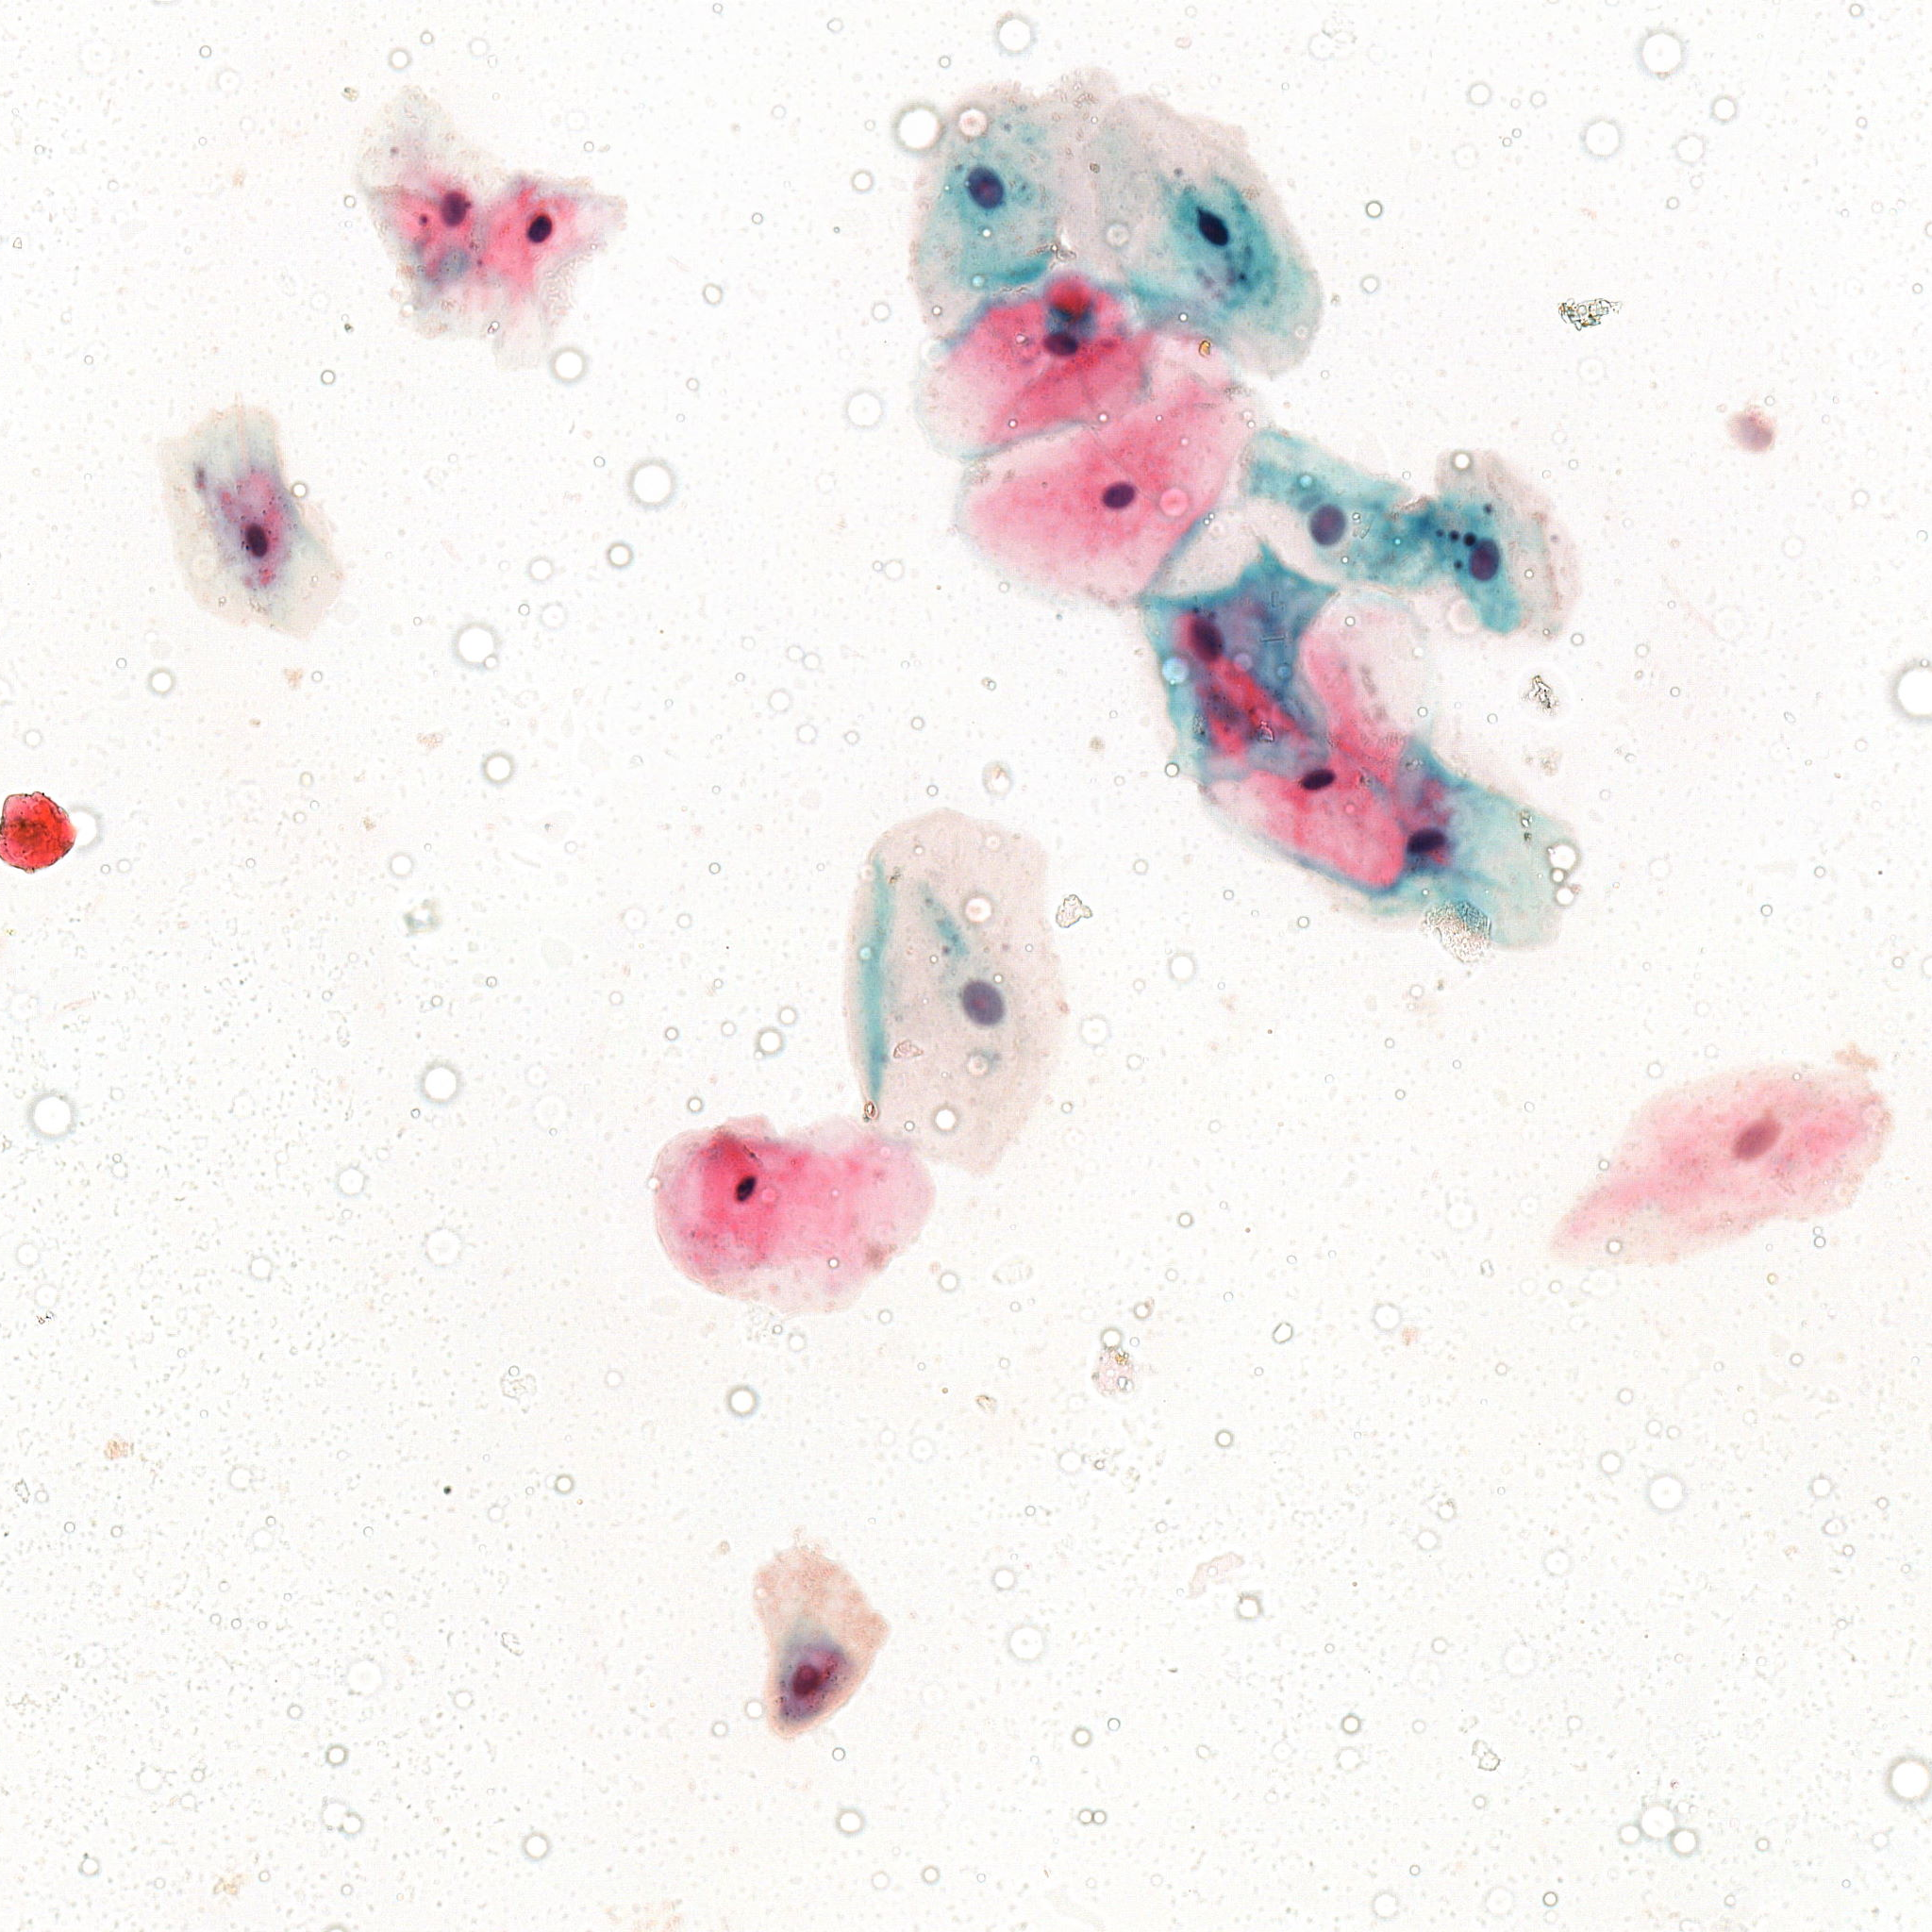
Oral exfoliative cytology (brush sample), Papanicolaou stain.
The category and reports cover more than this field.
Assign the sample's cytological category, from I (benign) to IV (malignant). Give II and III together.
Category I: normal or benign squamous epithelial cells, no cytological atypia.
Patient's initial cytology report: Normal.
Review of this slide: NILM.
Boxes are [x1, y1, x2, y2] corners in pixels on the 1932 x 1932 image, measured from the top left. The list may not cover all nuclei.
Nuclei: [968, 170, 1002, 208]; [441, 190, 466, 225]; [1200, 210, 1227, 245]; [529, 214, 552, 242]; [1044, 332, 1075, 355]; [1102, 483, 1135, 508]; [1309, 506, 1345, 543]; [248, 524, 268, 555]; [1472, 539, 1497, 581]; [1190, 618, 1223, 661]; [1299, 770, 1336, 791]; [1406, 828, 1446, 852]; [962, 982, 1004, 1024]; [1733, 1120, 1781, 1159]; [736, 1177, 757, 1201]; [792, 1666, 819, 1699]